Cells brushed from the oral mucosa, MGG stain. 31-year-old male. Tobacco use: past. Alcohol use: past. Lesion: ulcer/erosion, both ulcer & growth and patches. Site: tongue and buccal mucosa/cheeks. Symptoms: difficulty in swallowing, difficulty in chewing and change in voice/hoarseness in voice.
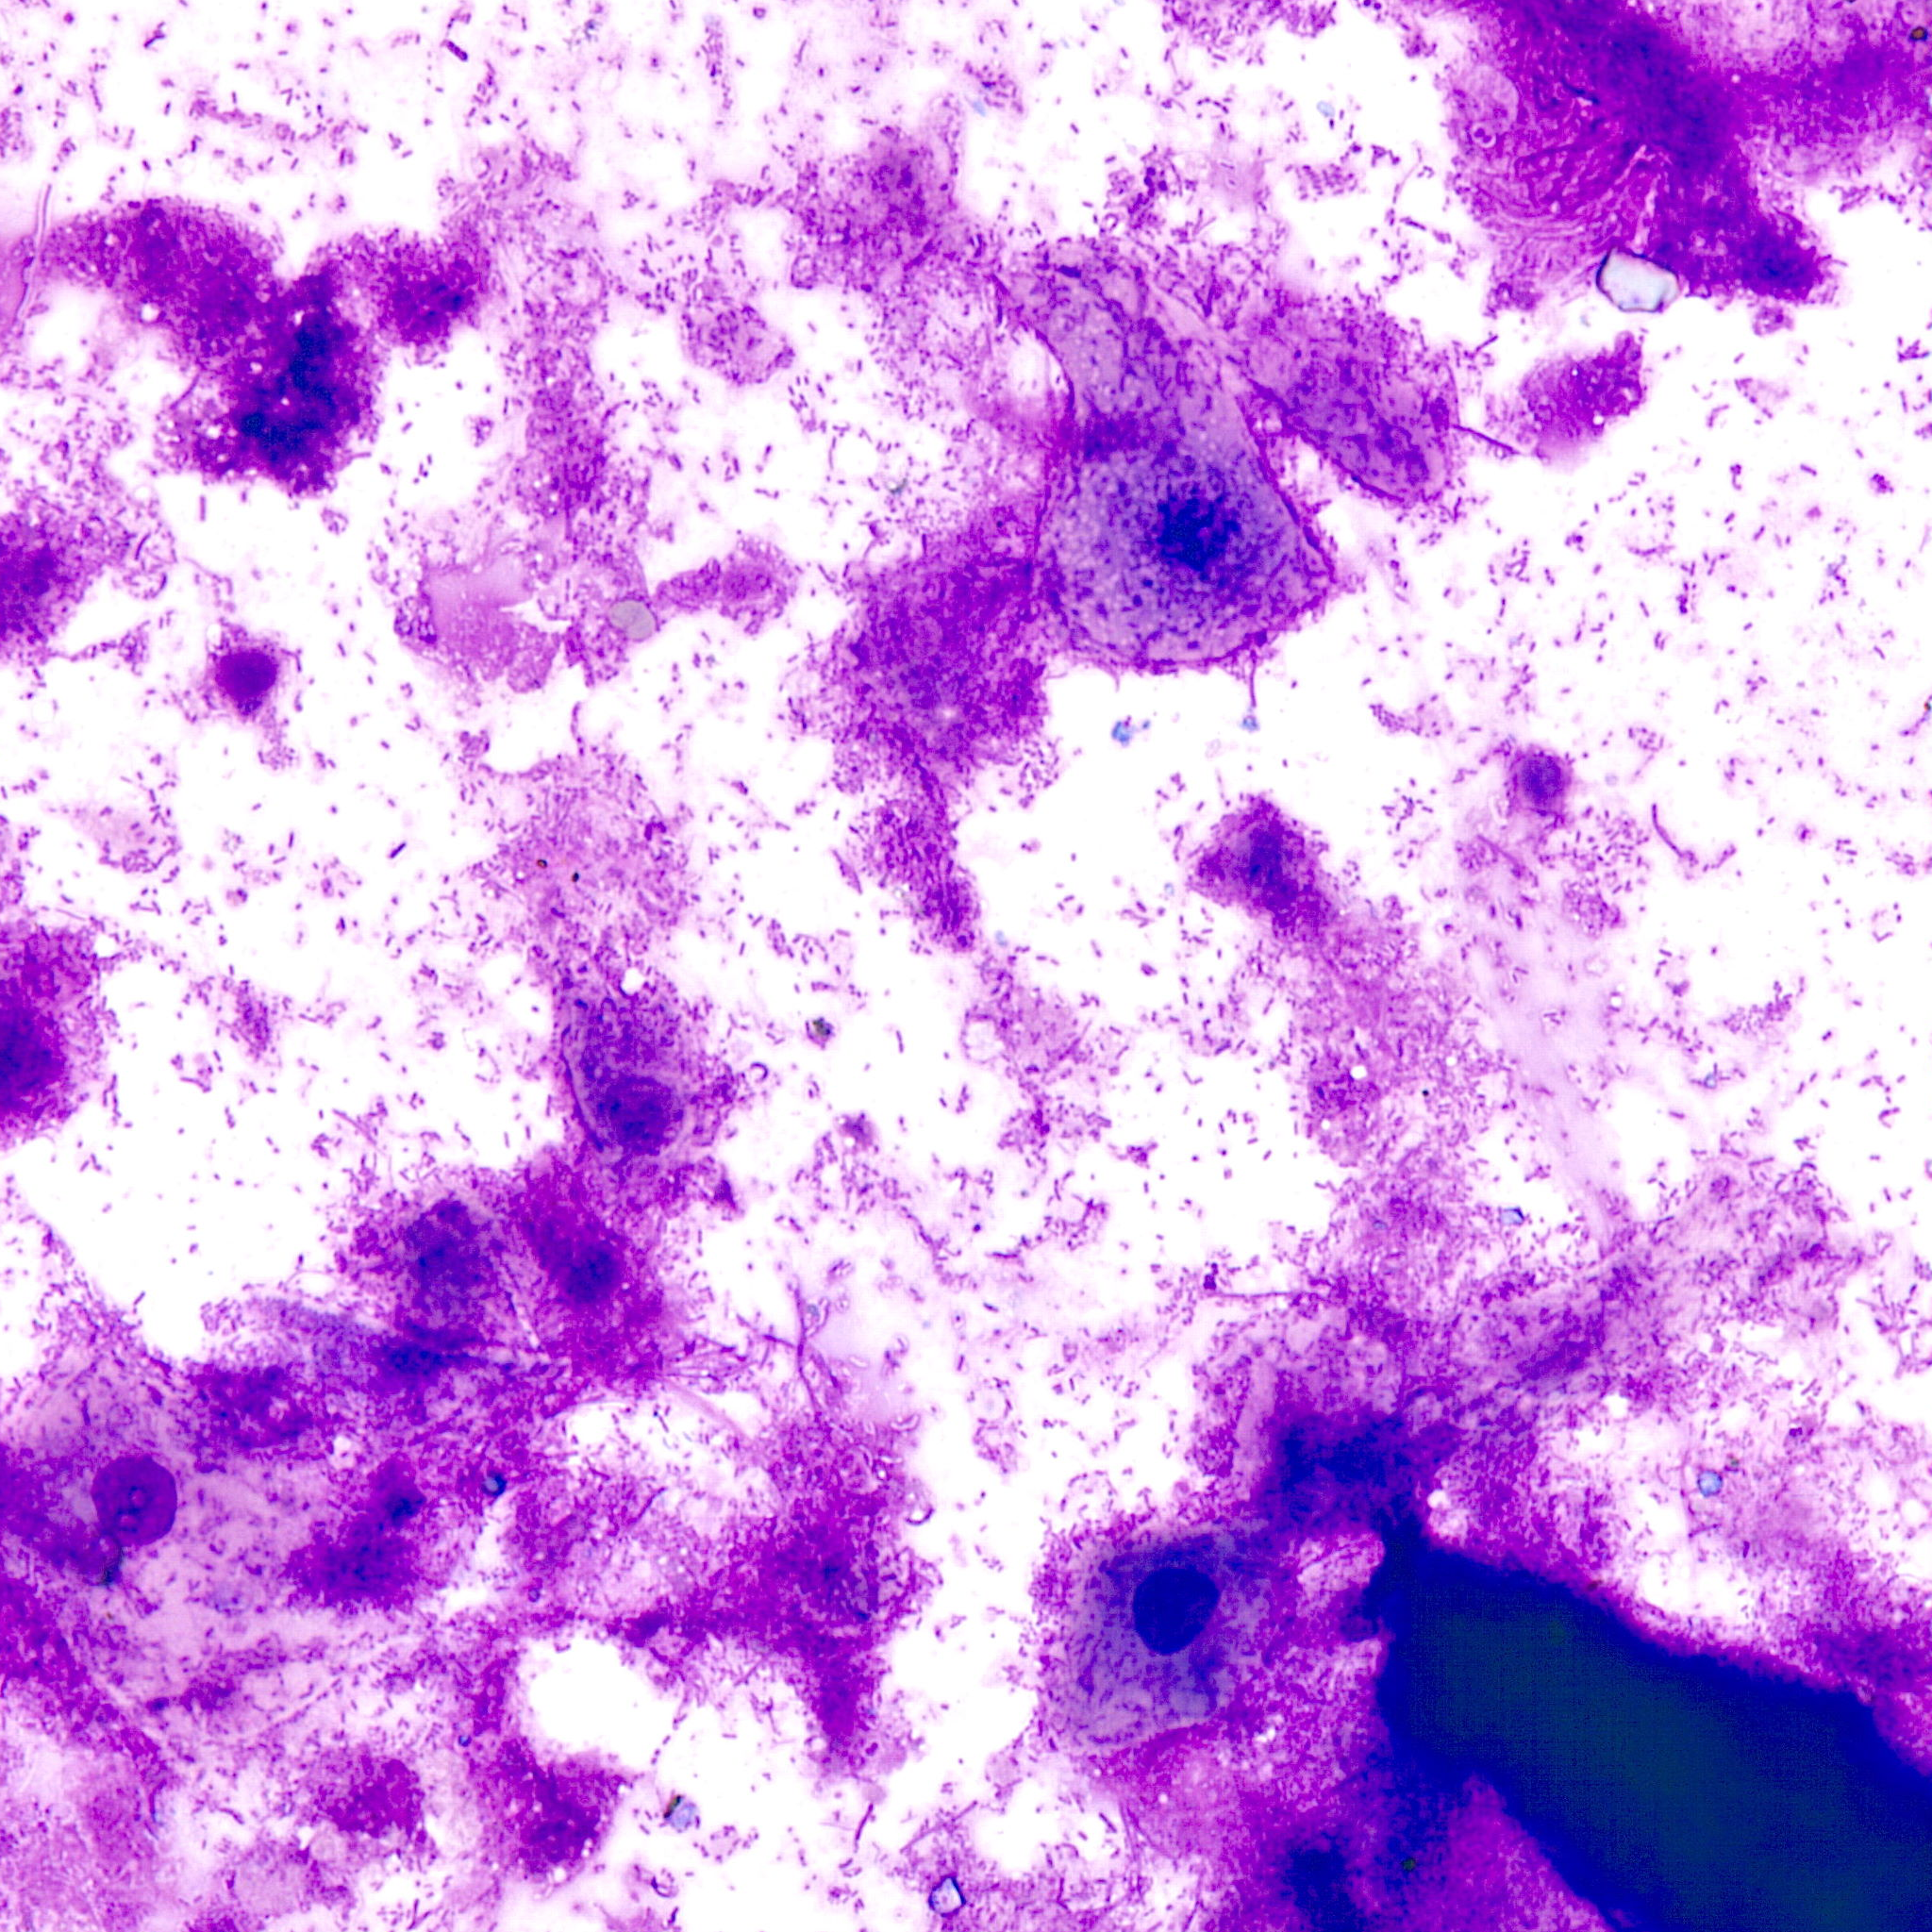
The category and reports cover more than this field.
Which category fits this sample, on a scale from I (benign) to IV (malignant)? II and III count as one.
Category II or III: mild changes up to atypical or suspicious cells, not definitely malignant.
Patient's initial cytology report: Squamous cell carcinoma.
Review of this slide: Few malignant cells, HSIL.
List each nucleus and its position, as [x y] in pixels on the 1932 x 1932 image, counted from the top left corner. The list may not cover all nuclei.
Nuclei: [1193 540]; [634 1117]; [135 1501]; [1176 1611]